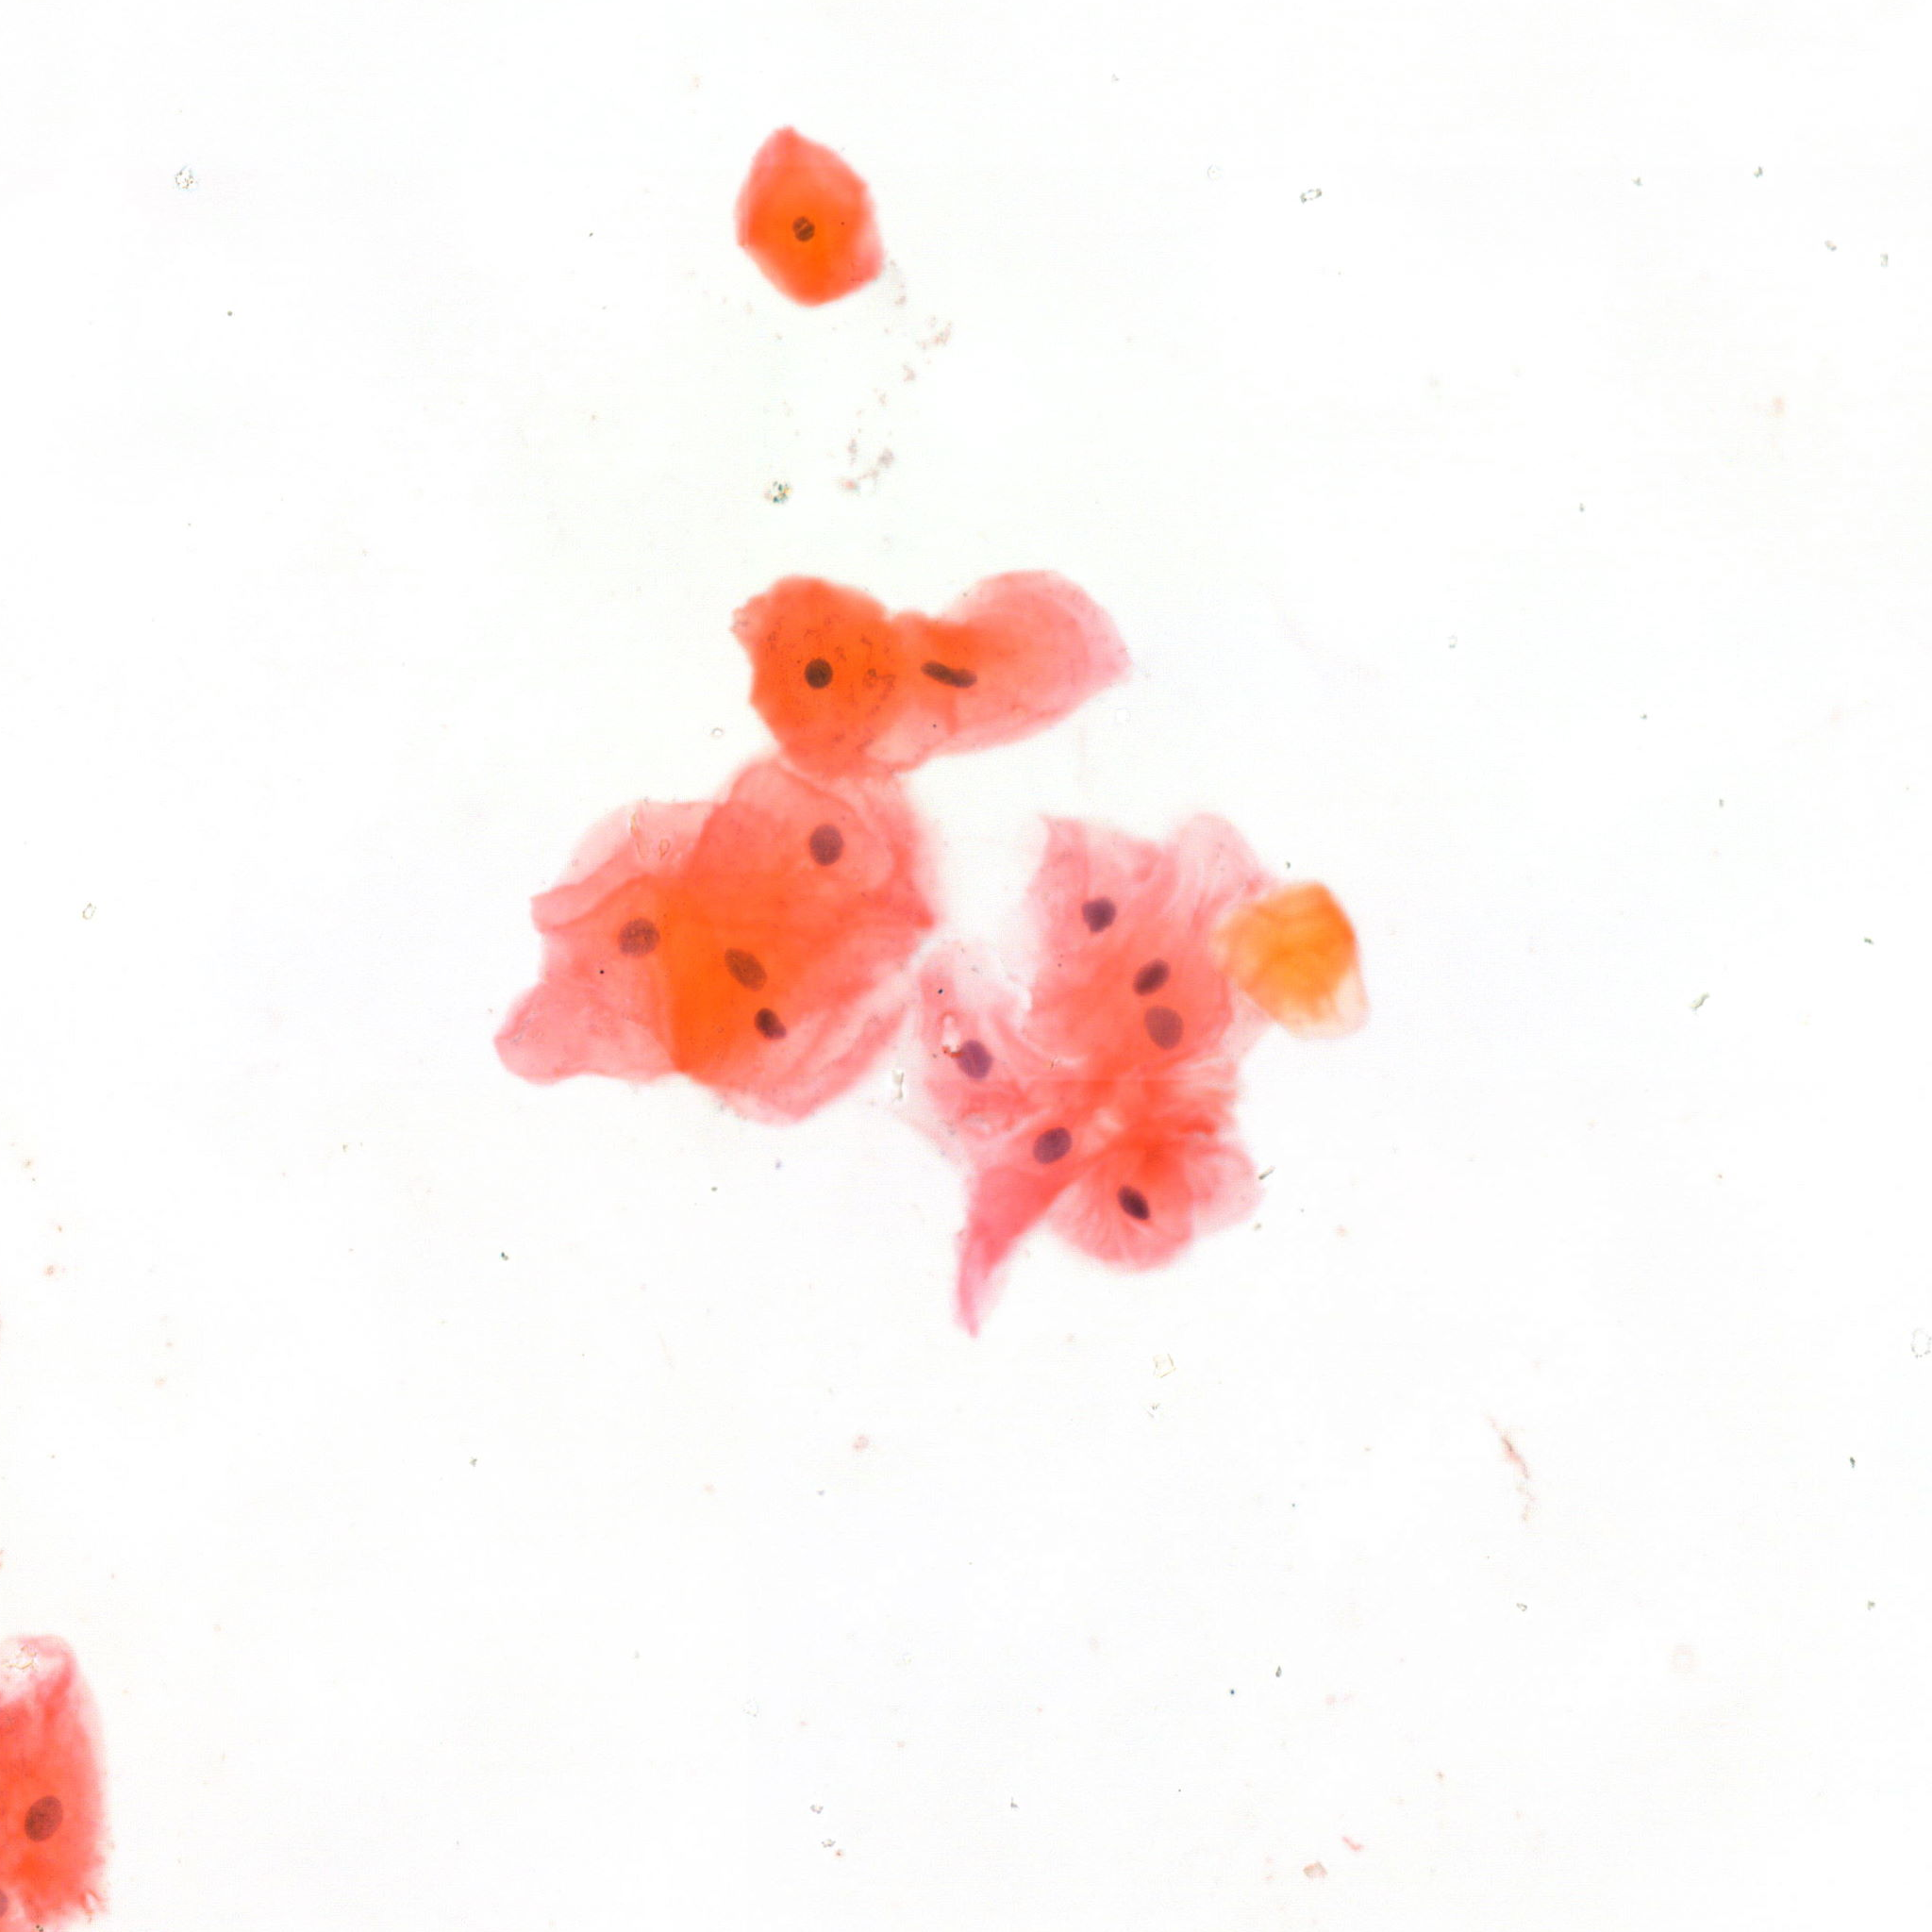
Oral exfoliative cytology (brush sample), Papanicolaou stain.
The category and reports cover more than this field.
Sample category I (scale I to IV): benign squamous cells without atypia.
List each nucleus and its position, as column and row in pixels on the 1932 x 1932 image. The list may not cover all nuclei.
Nuclei: column 804, row 229; column 819, row 674; column 948, row 675; column 826, row 846; column 1099, row 915; column 639, row 939; column 746, row 971; column 1152, row 978; column 770, row 1025; column 1164, row 1030; column 974, row 1059; column 1051, row 1146; column 1133, row 1203; column 44, row 1818
Original report on the patient: Normal.
Later read of this slide: Normal.